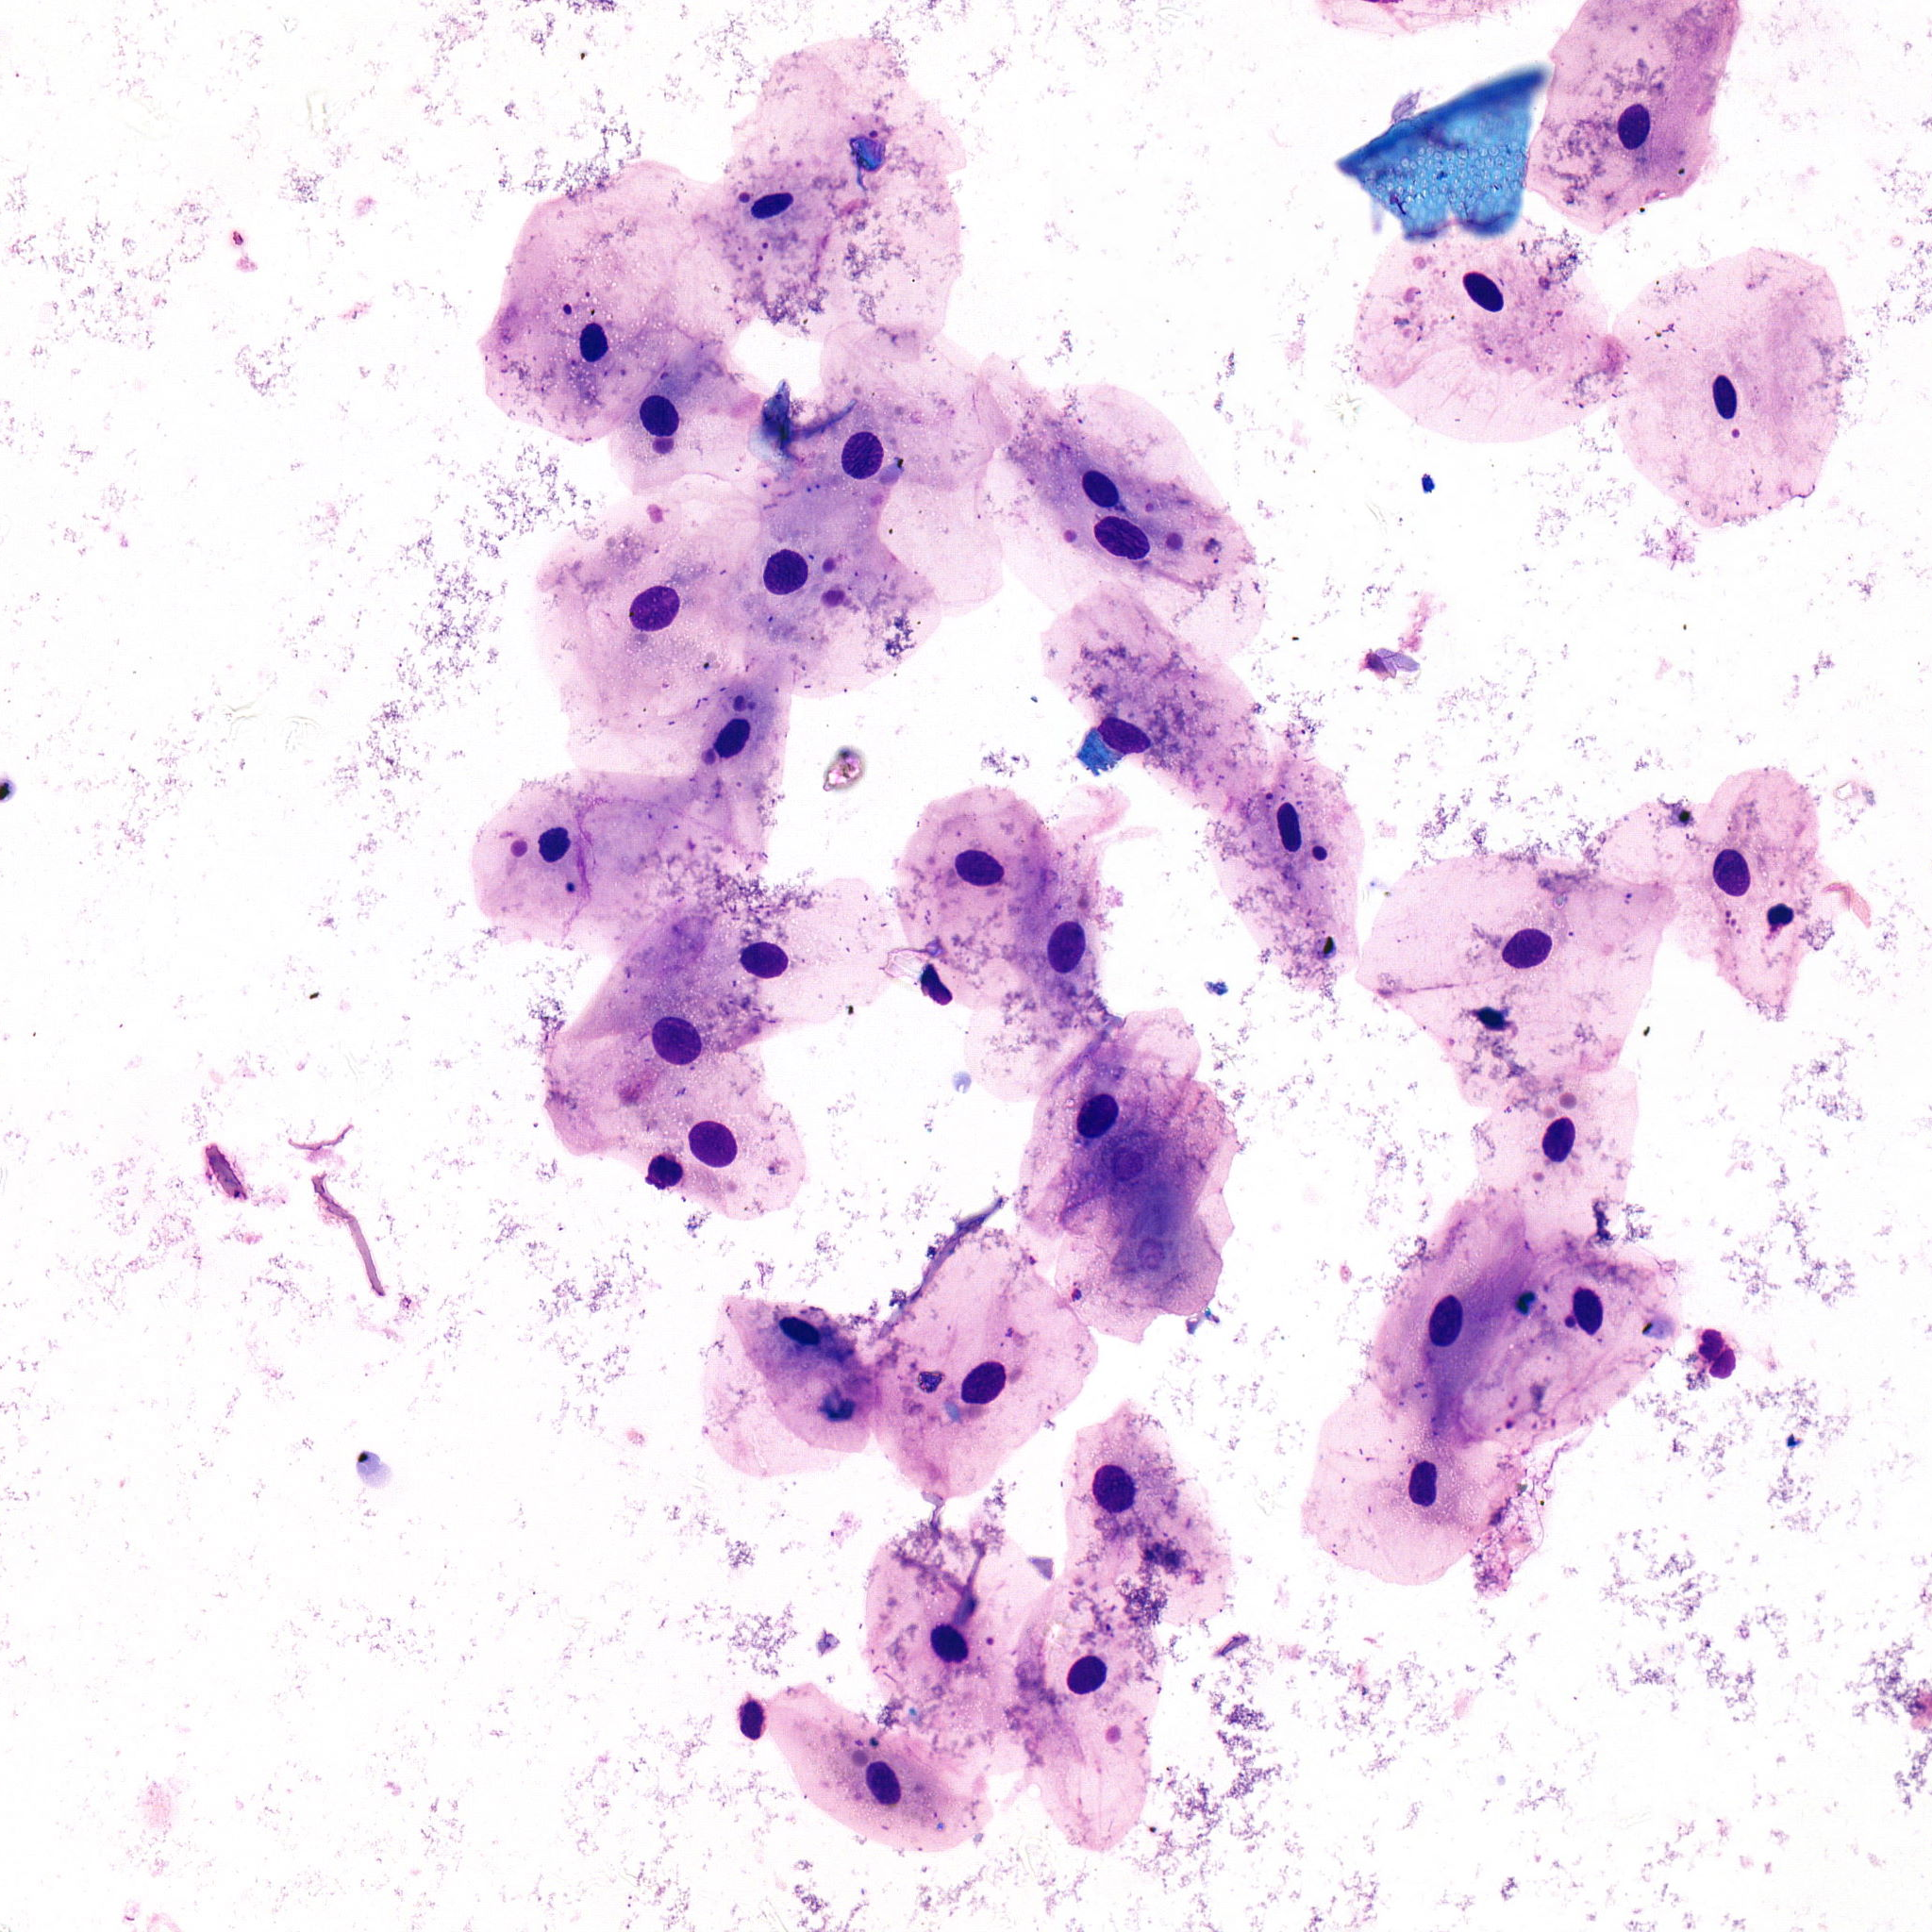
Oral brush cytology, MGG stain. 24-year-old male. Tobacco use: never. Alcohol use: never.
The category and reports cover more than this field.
The sample was graded category I on a scale from I to IV: benign squamous cells without atypia.
First report, for the patient: Normal.
Second report, for this slide: Normal.
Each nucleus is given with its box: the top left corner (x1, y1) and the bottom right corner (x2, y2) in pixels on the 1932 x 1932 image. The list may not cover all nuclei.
Nuclei: x1=1618, y1=103, x2=1650, y2=150; x1=752, y1=192, x2=795, y2=219; x1=1463, y1=272, x2=1503, y2=312; x1=578, y1=324, x2=609, y2=363; x1=1714, y1=375, x2=1737, y2=419; x1=639, y1=396, x2=679, y2=437; x1=841, y1=431, x2=884, y2=479; x1=1082, y1=469, x2=1121, y2=508; x1=1092, y1=516, x2=1150, y2=561; x1=763, y1=549, x2=808, y2=594; x1=628, y1=585, x2=681, y2=633; x1=1099, y1=719, x2=1150, y2=754; x1=714, y1=719, x2=751, y2=758; x1=1277, y1=803, x2=1301, y2=852; x1=539, y1=827, x2=572, y2=863; x1=955, y1=850, x2=1005, y2=886; x1=1713, y1=849, x2=1751, y2=898; x1=1048, y1=922, x2=1085, y2=973; x1=1503, y1=928, x2=1552, y2=970; x1=740, y1=942, x2=789, y2=977; x1=1475, y1=1007, x2=1505, y2=1031; x1=652, y1=1017, x2=702, y2=1064; x1=1078, y1=1094, x2=1120, y2=1139; x1=1541, y1=1116, x2=1575, y2=1162; x1=689, y1=1121, x2=736, y2=1167; x1=1574, y1=1288, x2=1603, y2=1336; x1=1430, y1=1295, x2=1463, y2=1347; x1=778, y1=1315, x2=821, y2=1346; x1=960, y1=1360, x2=1006, y2=1405; x1=1408, y1=1460, x2=1437, y2=1506; x1=1092, y1=1465, x2=1135, y2=1512; x1=931, y1=1624, x2=969, y2=1662; x1=1066, y1=1655, x2=1108, y2=1695; x1=865, y1=1761, x2=902, y2=1805